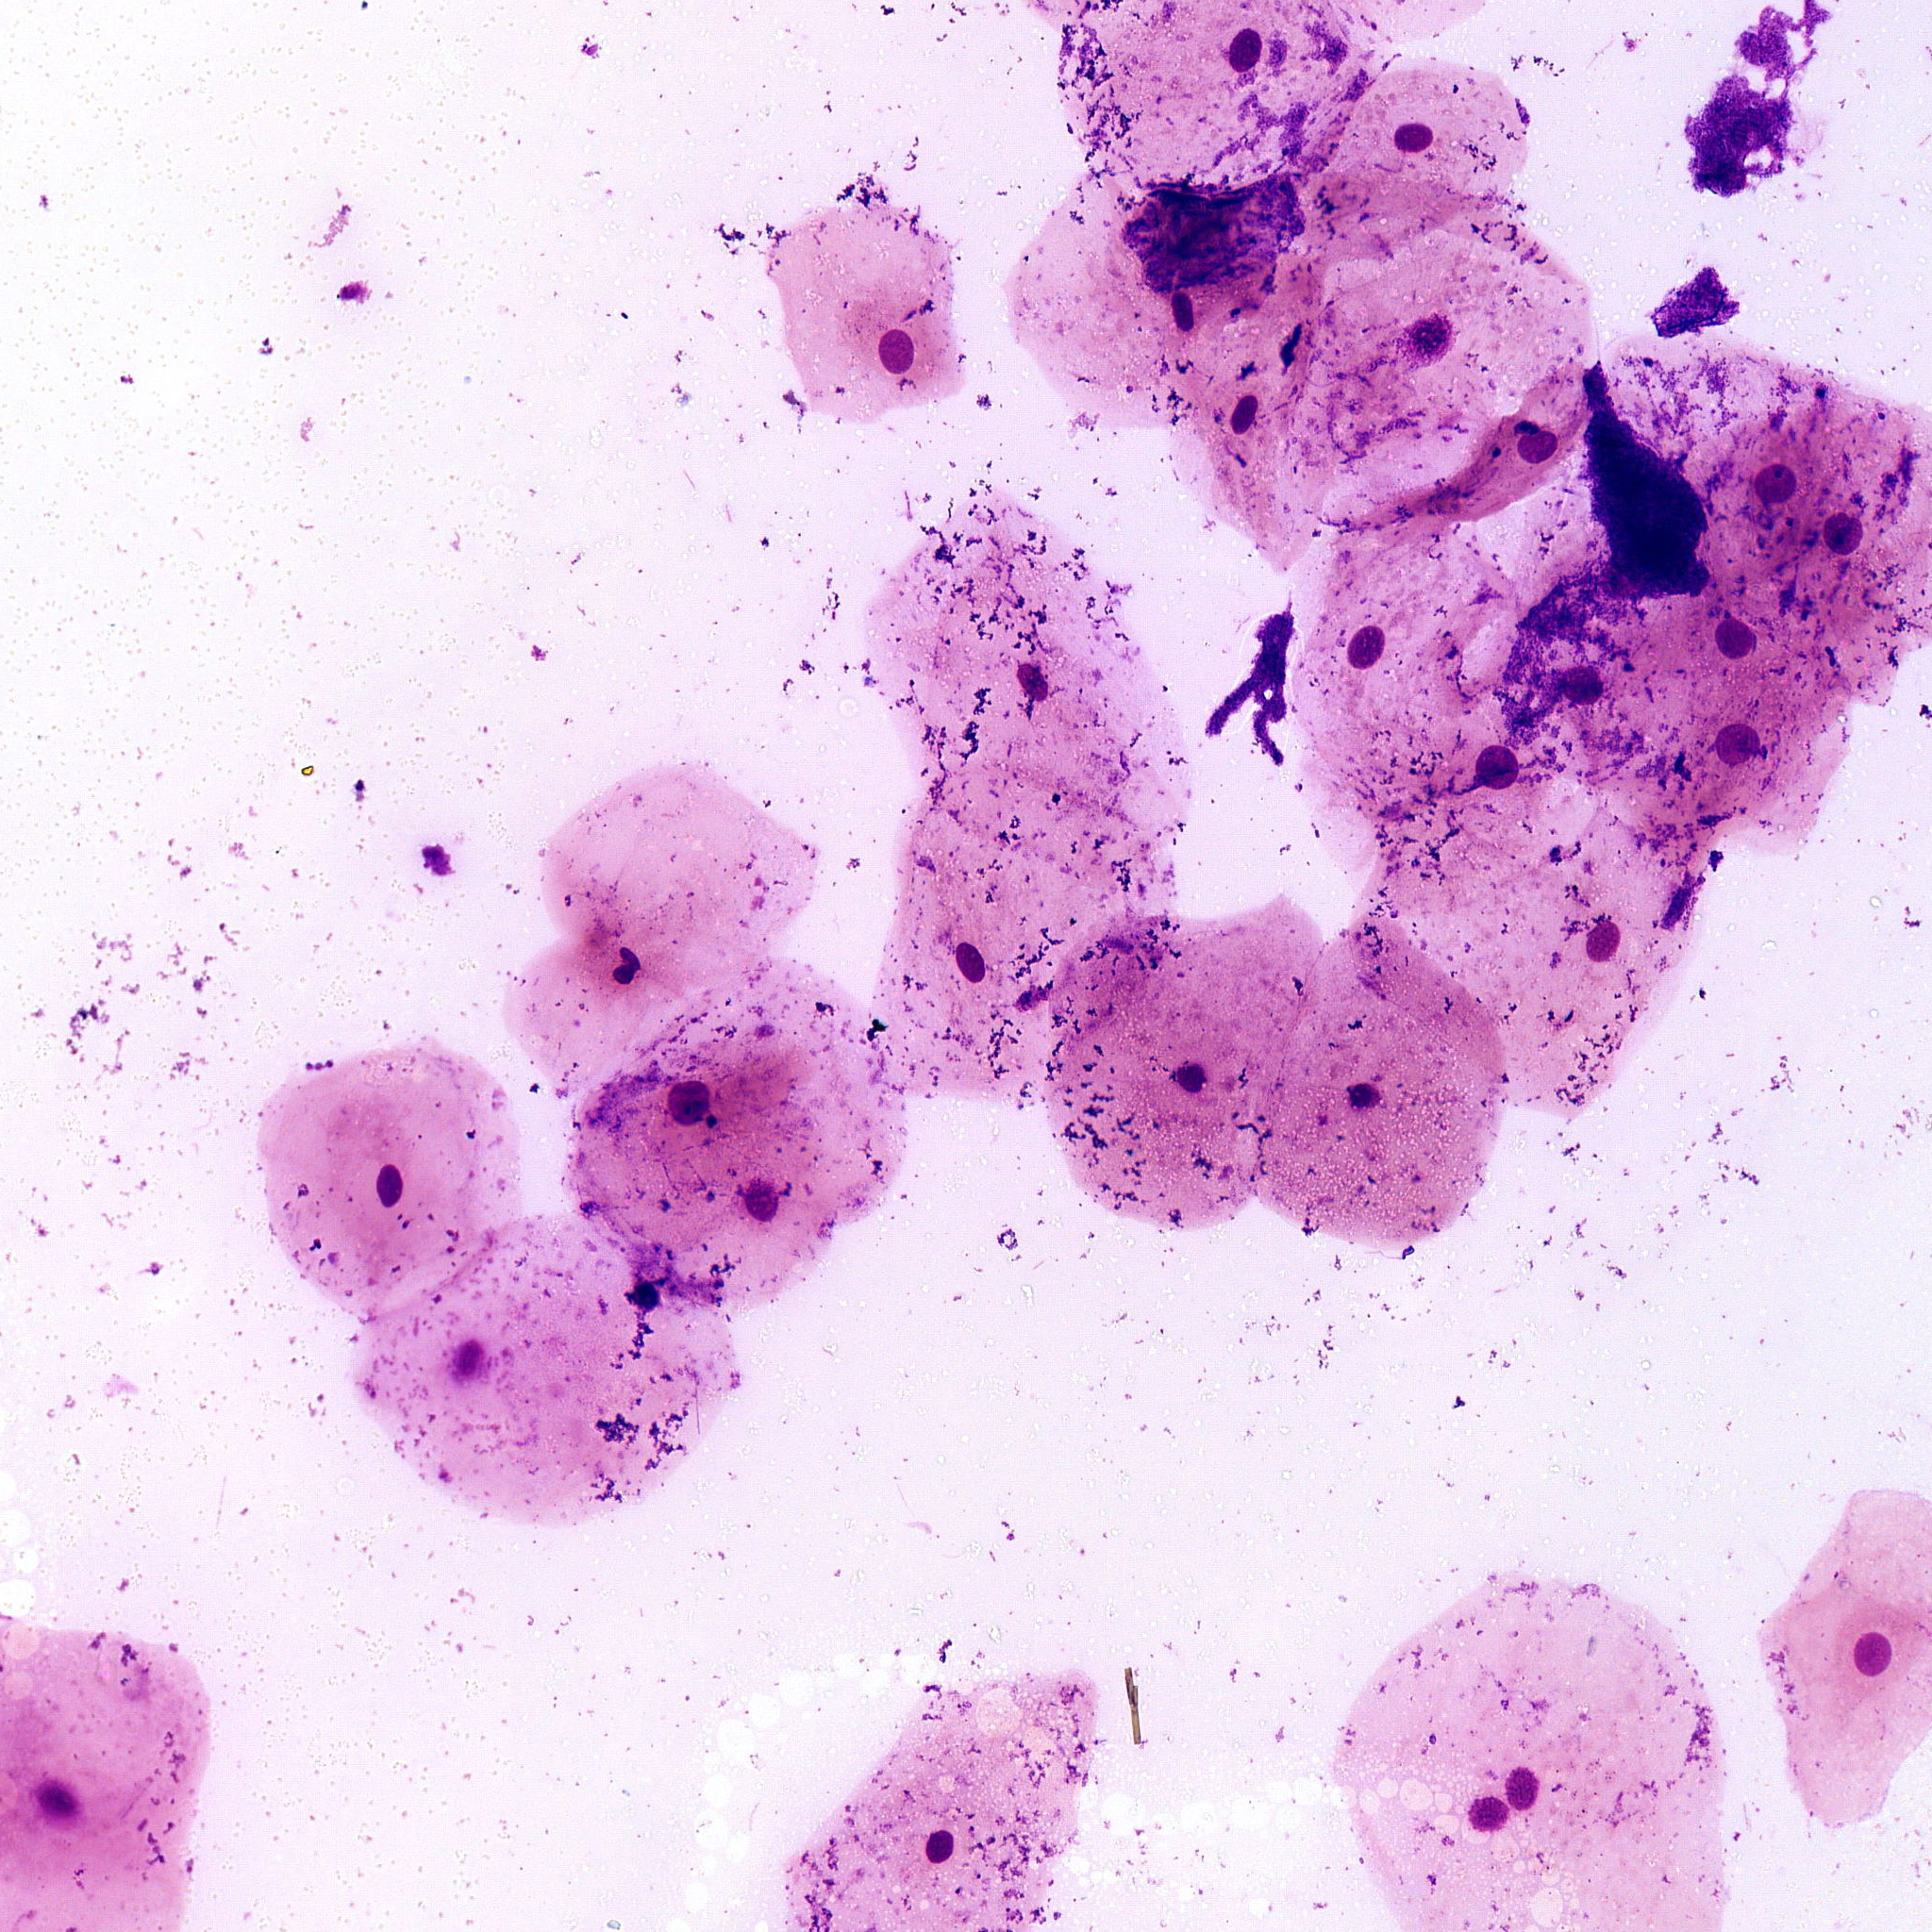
Oral exfoliative cytology (brush sample), May-Grünwald-Giemsa stain.
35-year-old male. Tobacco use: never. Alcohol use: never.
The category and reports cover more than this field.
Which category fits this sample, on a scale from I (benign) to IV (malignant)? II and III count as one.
Category I: benign squamous cells without atypia.
Original report on the patient: Normal.
Later read of this slide: NILM.
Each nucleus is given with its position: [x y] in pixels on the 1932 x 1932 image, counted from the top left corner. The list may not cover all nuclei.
Nuclei: [1244 50]; [1414 138]; [1182 310]; [896 352]; [1244 414]; [1538 447]; [1775 485]; [1842 533]; [1735 638]; [1366 647]; [1032 683]; [1580 685]; [1738 744]; [1496 766]; [1603 940]; [970 962]; [1190 1078]; [1365 1096]; [689 1102]; [389 1185]; [762 1201]; [470 1359]; [1873 1654]; [1522 1789]; [58 1800]; [1489 1813]; [939 1847]